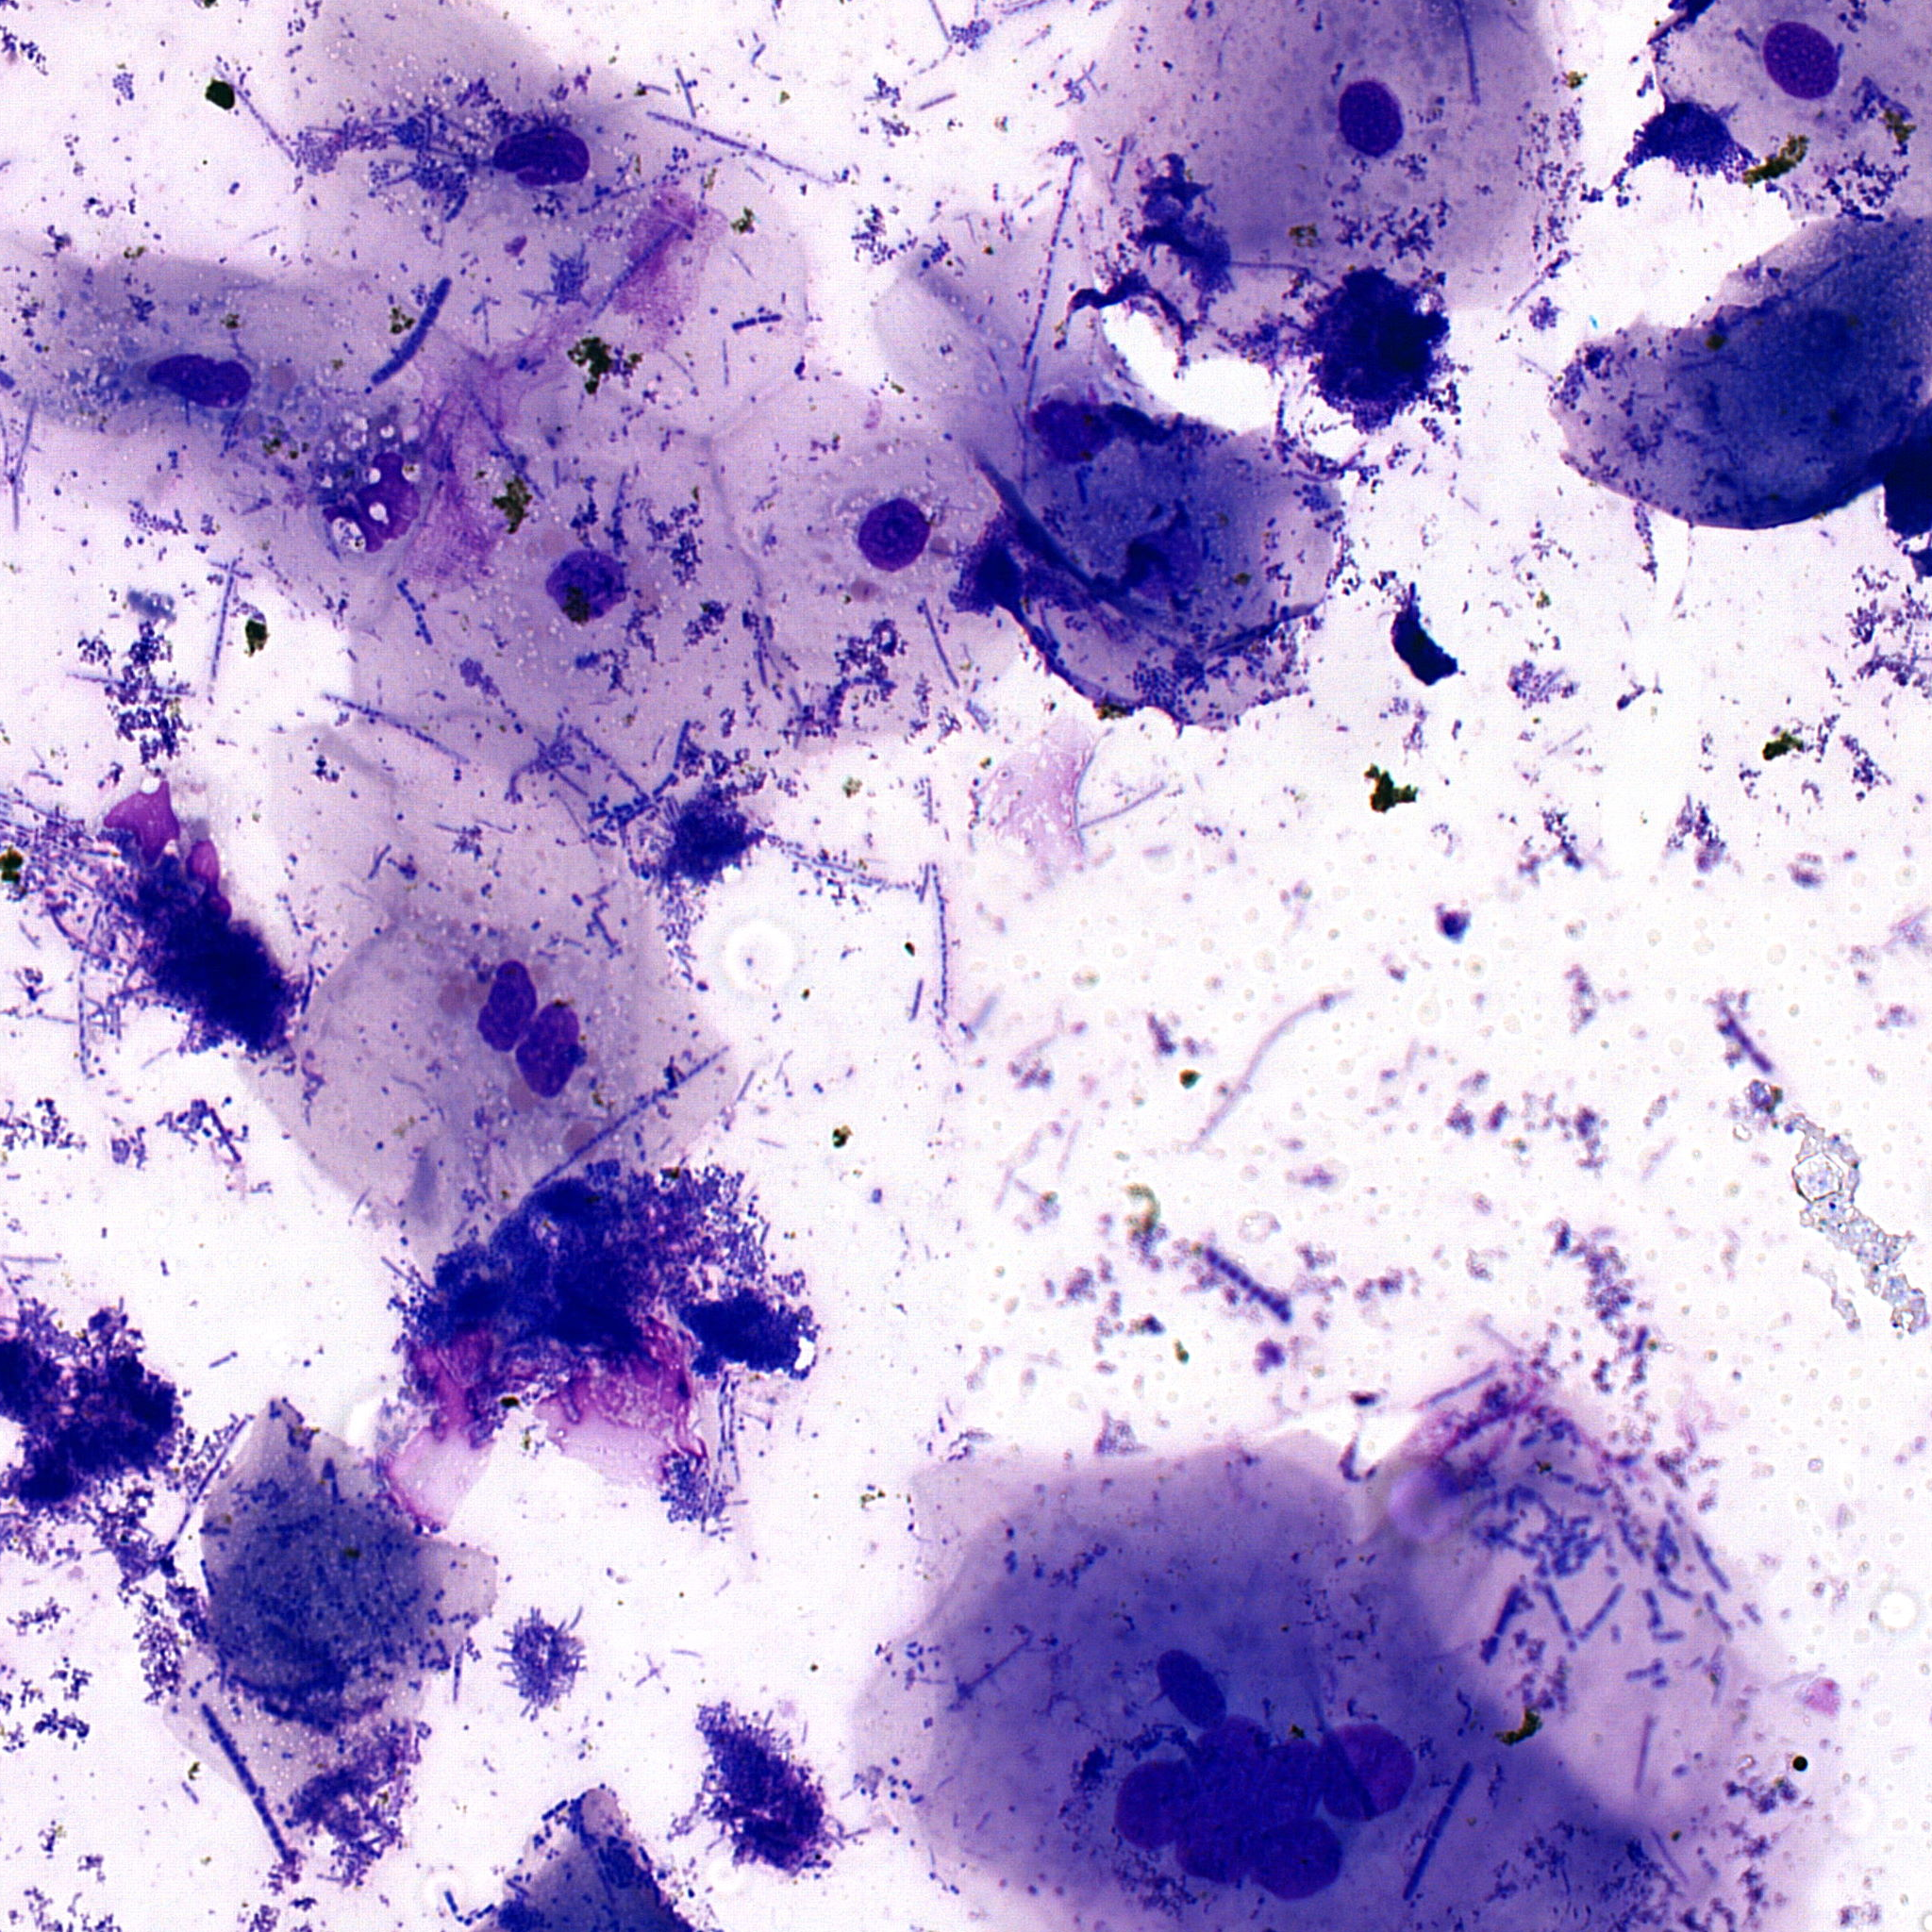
Oral brush cytology, May-Grünwald-Giemsa stain.
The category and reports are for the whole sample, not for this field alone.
Sample category I (scale I to IV): normal or benign squamous epithelial cells, no cytological atypia.
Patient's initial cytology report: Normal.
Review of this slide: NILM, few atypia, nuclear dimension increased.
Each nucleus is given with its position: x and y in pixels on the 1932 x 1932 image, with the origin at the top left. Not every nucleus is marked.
Nuclei: x=1800, y=60; x=1370, y=118; x=541, y=157; x=200, y=380; x=1074, y=433; x=893, y=533; x=1163, y=561; x=586, y=586; x=507, y=1006; x=550, y=1049; x=1366, y=1774; x=1151, y=1802; x=1296, y=1859